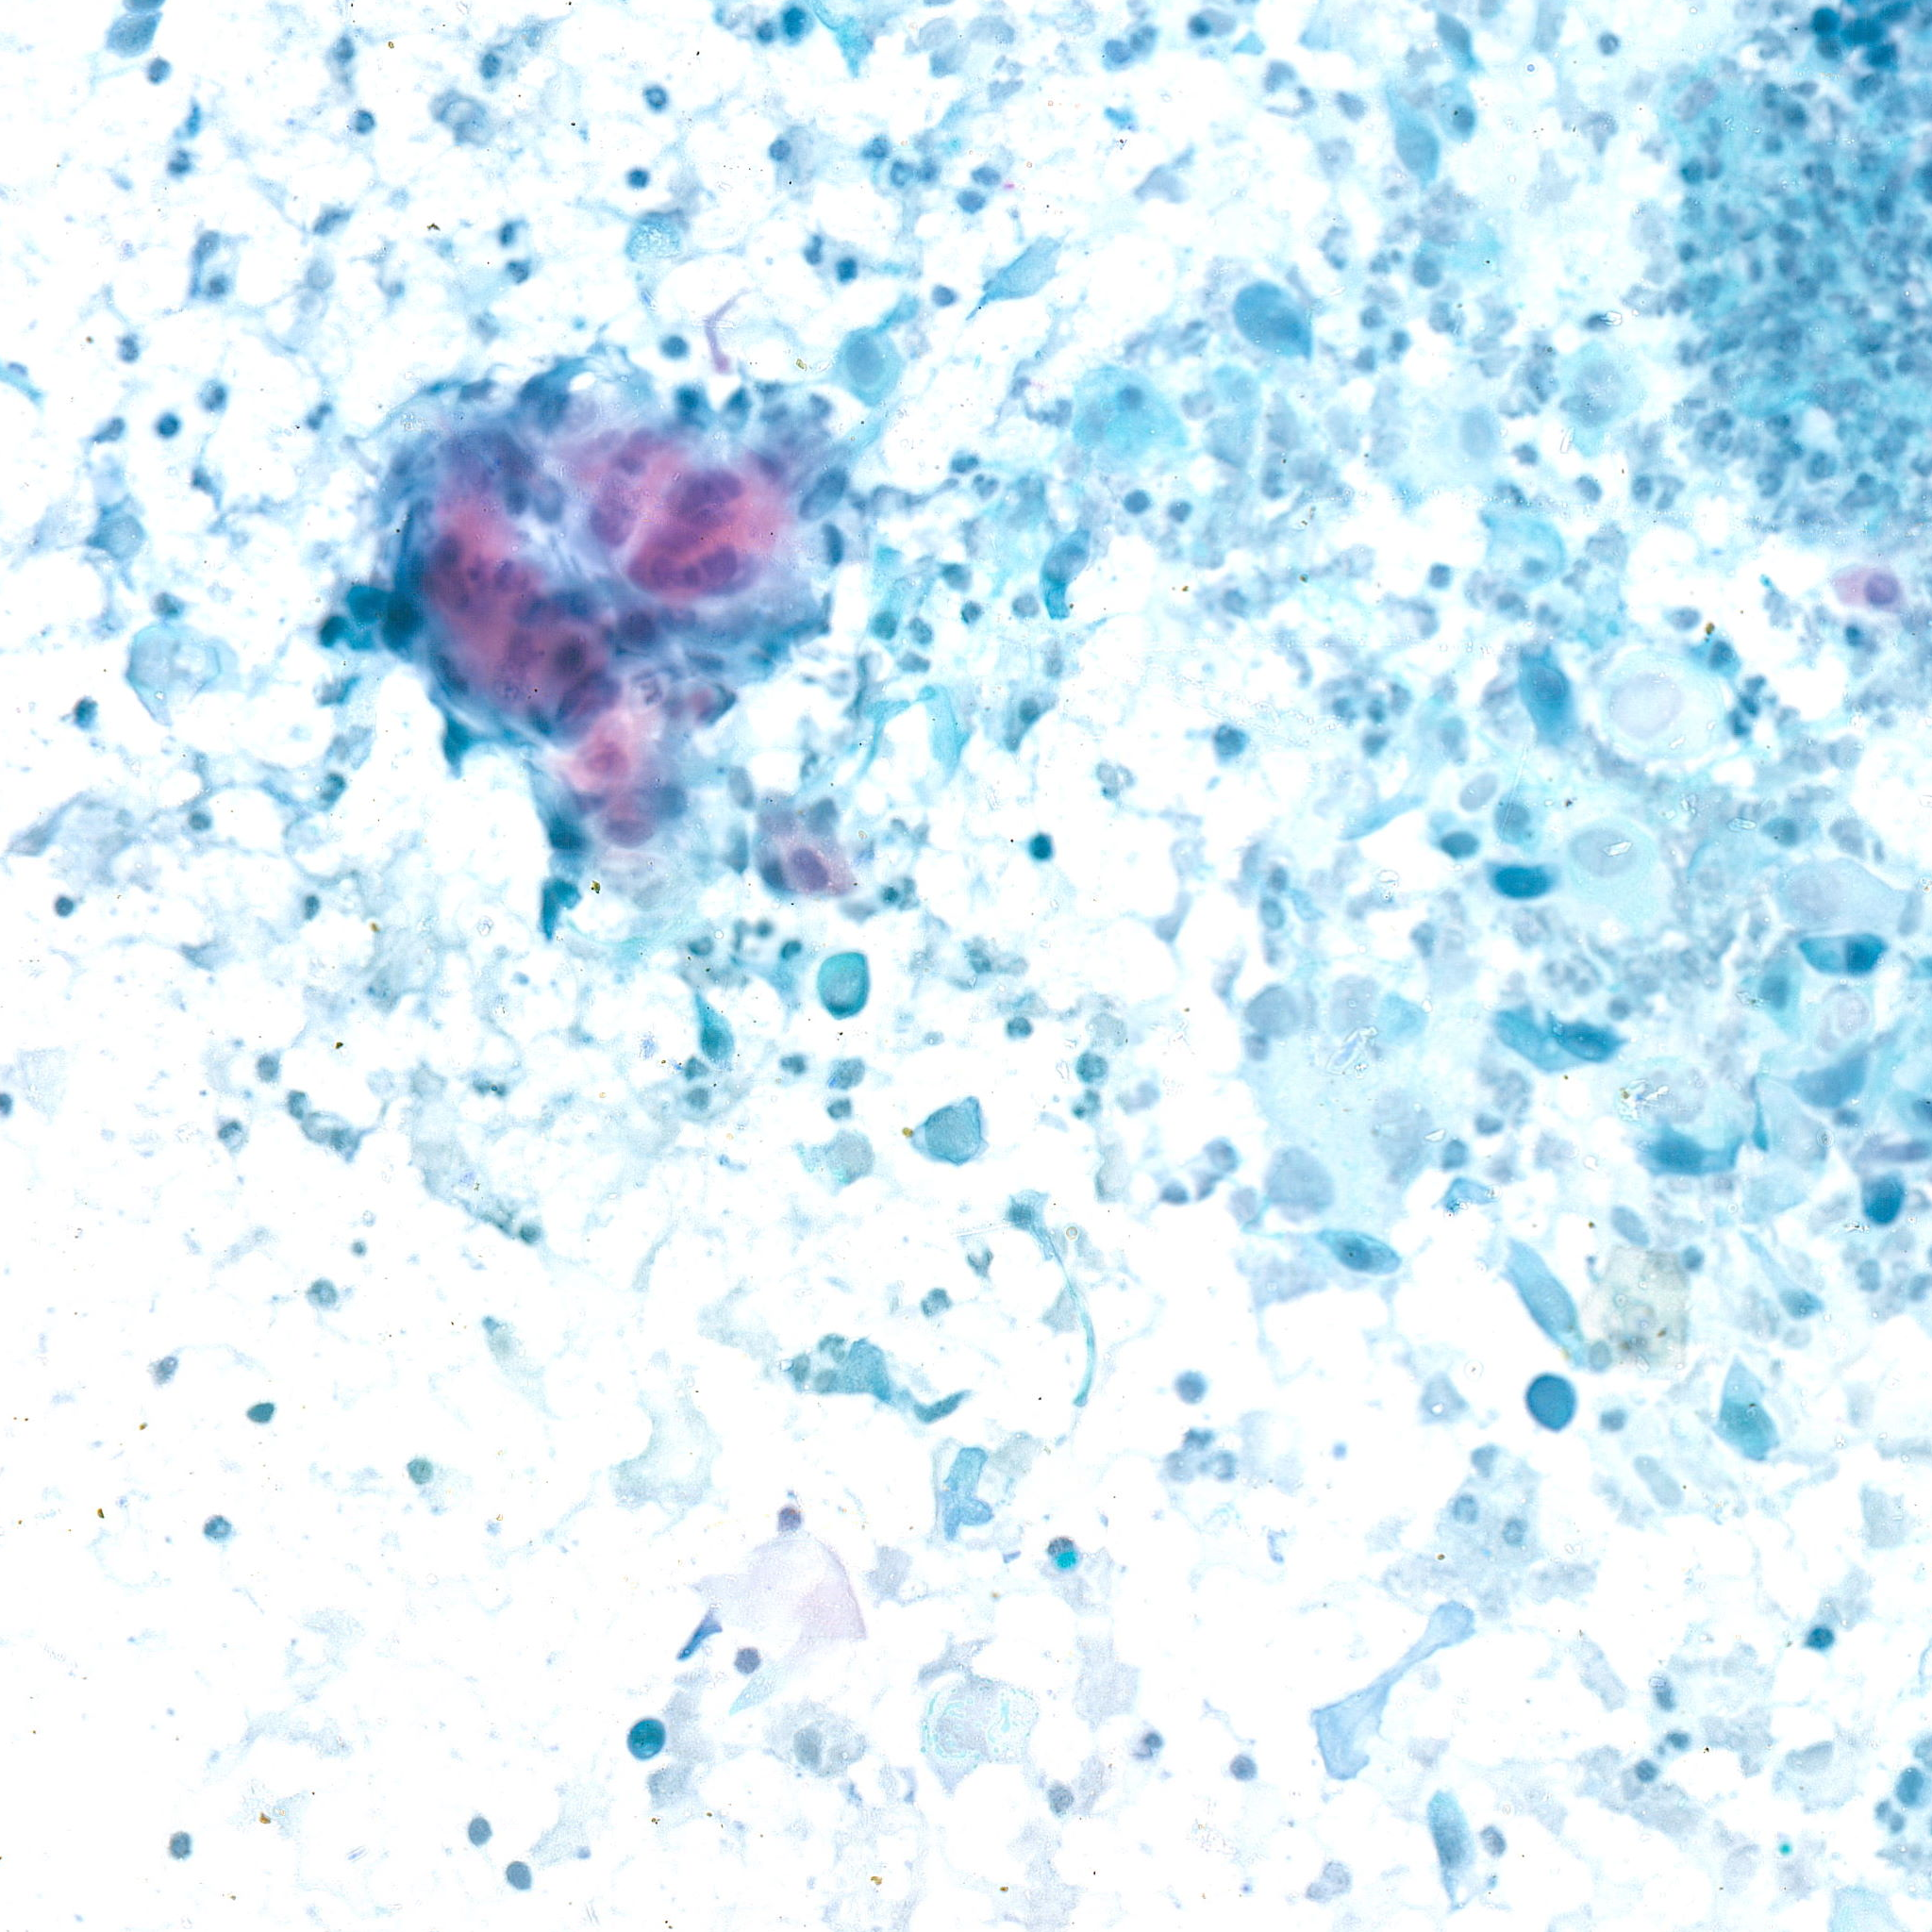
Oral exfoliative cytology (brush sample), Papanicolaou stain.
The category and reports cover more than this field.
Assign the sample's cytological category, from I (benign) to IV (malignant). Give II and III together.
Category IV: malignant cells.
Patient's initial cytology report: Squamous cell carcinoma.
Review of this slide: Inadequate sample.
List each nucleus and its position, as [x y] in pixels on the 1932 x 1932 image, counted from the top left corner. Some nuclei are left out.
Nuclei: [707 496]; [551 498]; [613 512]; [450 570]; [366 605]; [541 611]; [638 633]; [571 654]; [588 707]; [605 759]; [630 833]; [809 868]